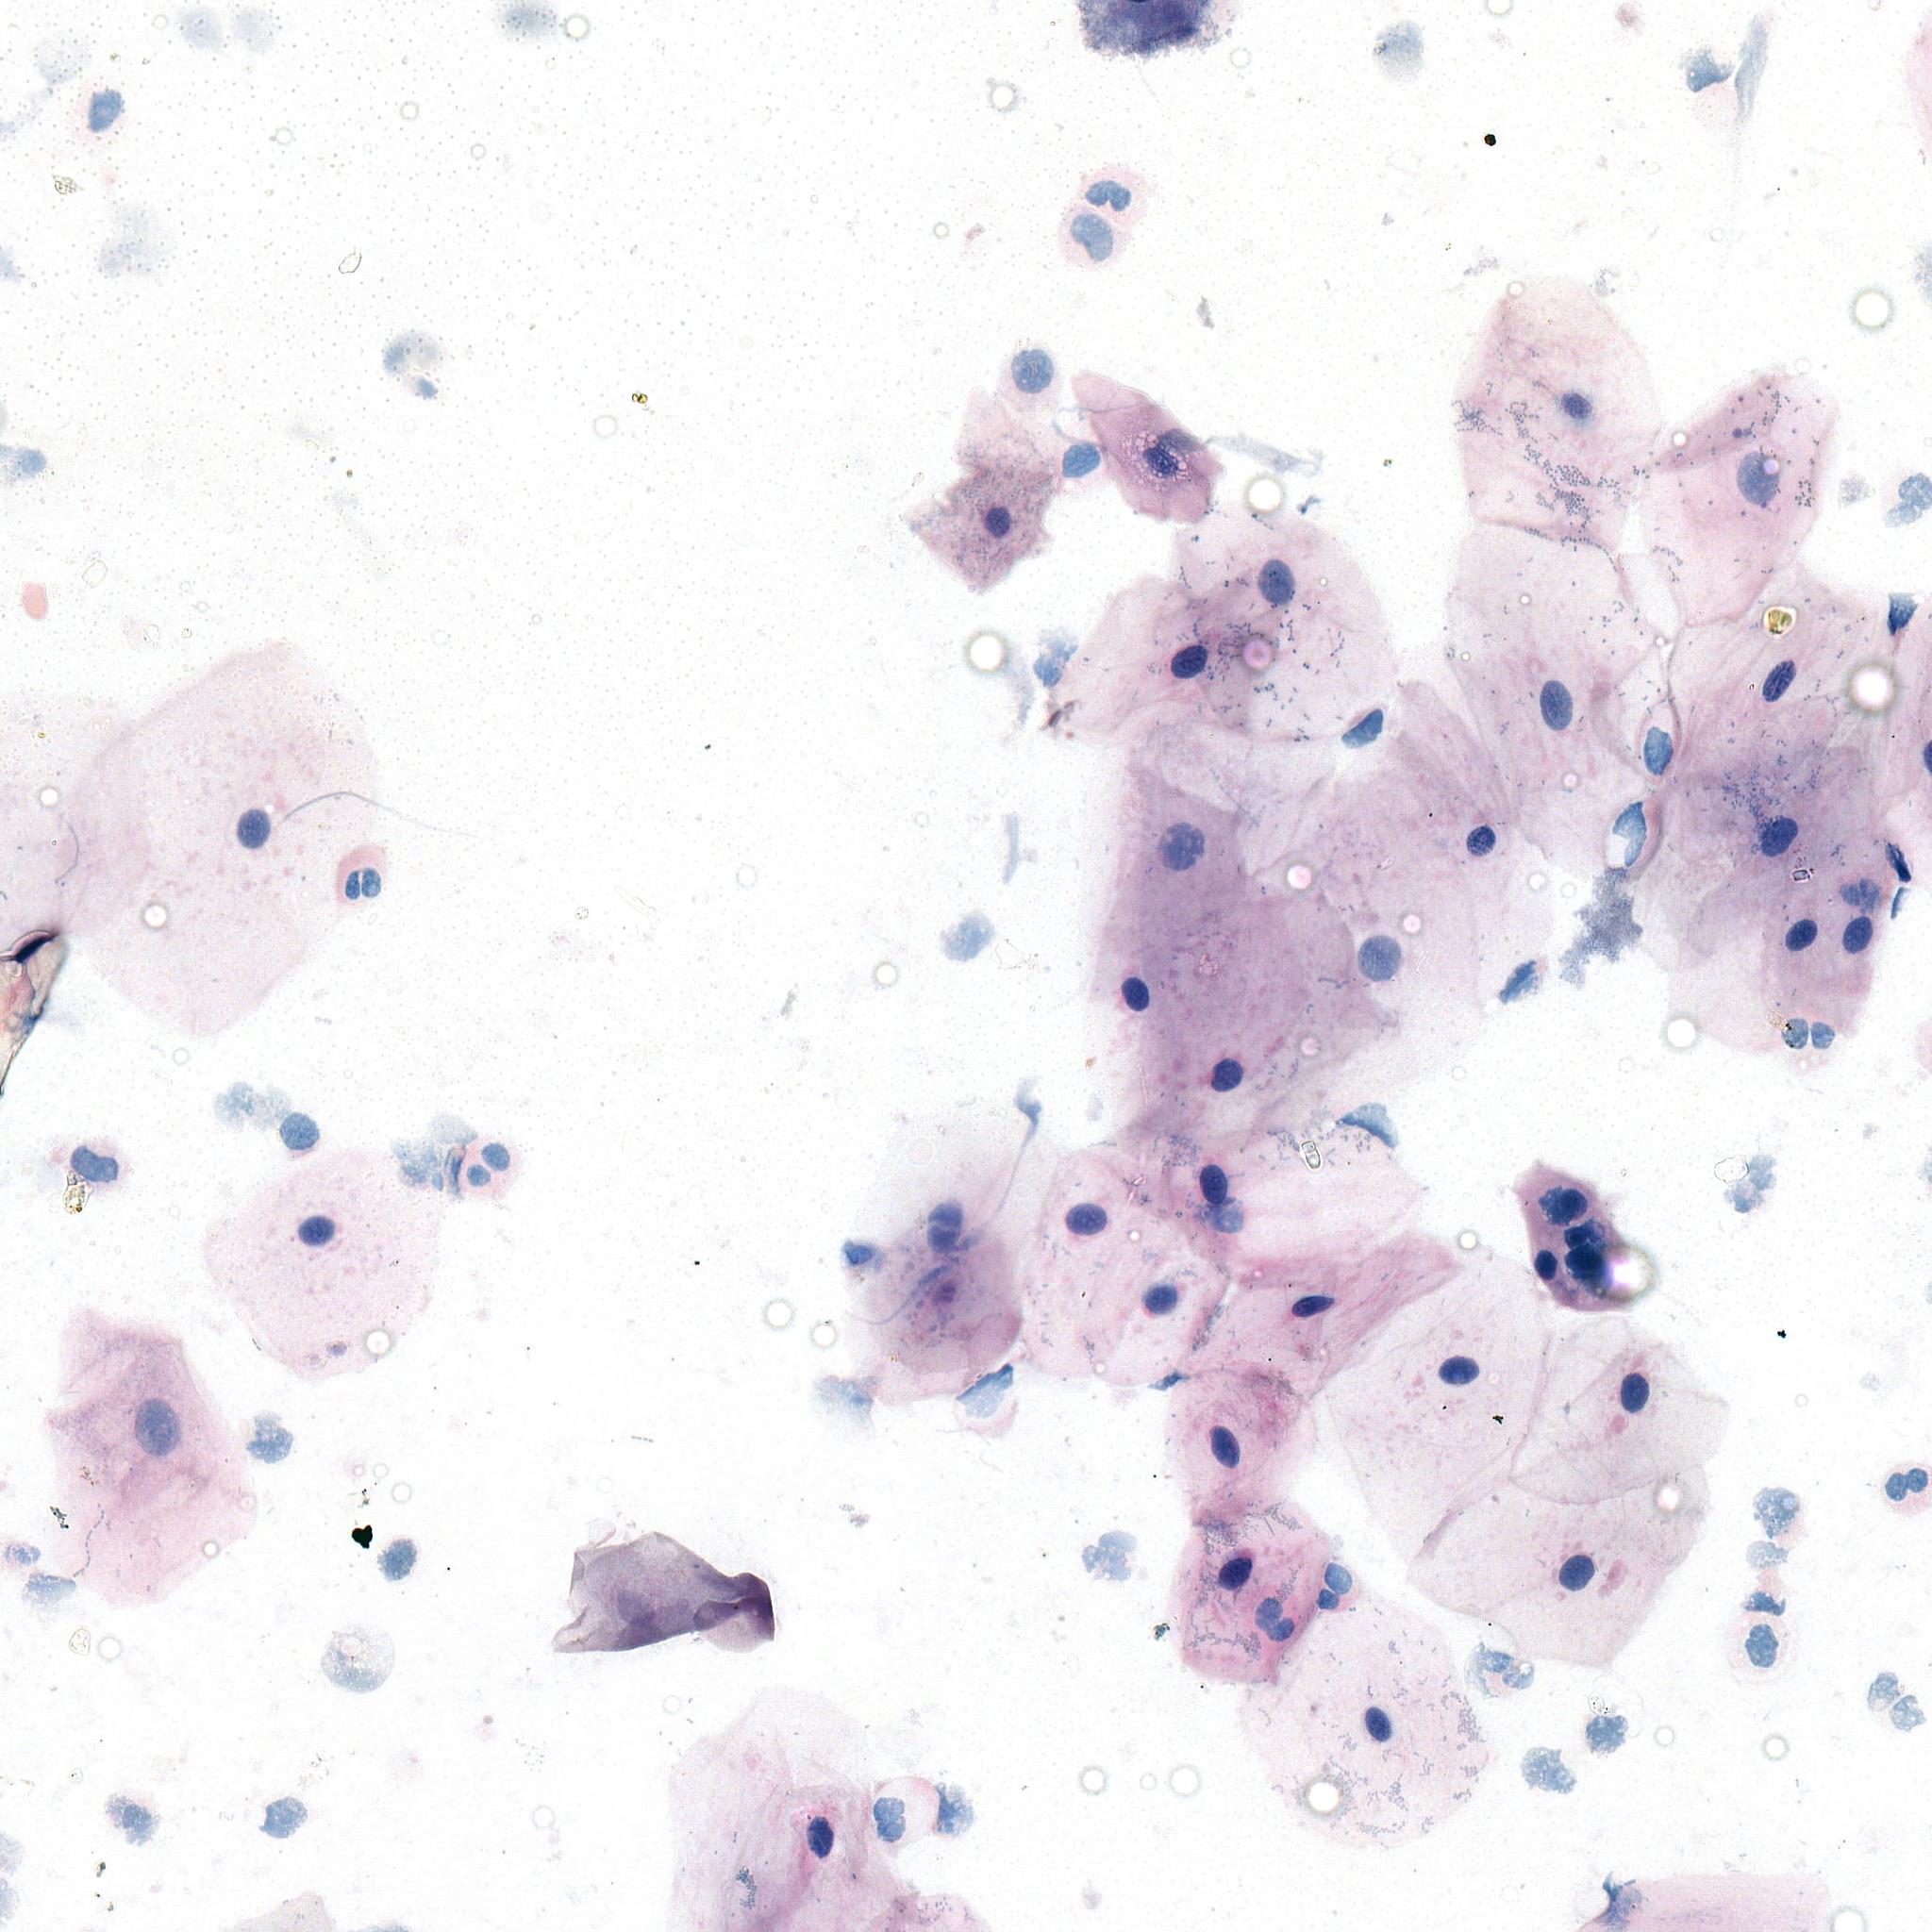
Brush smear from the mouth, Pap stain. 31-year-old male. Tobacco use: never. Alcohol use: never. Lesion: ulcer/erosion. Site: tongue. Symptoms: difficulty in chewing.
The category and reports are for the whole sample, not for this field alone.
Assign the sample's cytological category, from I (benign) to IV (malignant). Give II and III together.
Category II or III: changes from mild to suspicious, short of a definite malignant diagnosis.
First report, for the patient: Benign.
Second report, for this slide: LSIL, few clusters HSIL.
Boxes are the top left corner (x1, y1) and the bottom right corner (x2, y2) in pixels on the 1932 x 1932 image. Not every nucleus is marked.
Nuclei: x1=1071, y1=215, x2=1112, y2=260; x1=1560, y1=391, x2=1591, y2=420; x1=1143, y1=448, x2=1177, y2=476; x1=1737, y1=452, x2=1778, y2=507; x1=984, y1=507, x2=1011, y2=537; x1=1257, y1=559, x2=1294, y2=606; x1=1171, y1=644, x2=1207, y2=678; x1=1762, y1=660, x2=1795, y2=701; x1=1540, y1=680, x2=1573, y2=730; x1=1341, y1=709, x2=1383, y2=747; x1=1644, y1=726, x2=1673, y2=774; x1=237, y1=808, x2=271, y2=848; x1=1760, y1=817, x2=1797, y2=856; x1=1466, y1=825, x2=1495, y2=856; x1=1158, y1=822, x2=1204, y2=871; x1=1785, y1=919, x2=1817, y2=950; x1=1842, y1=916, x2=1873, y2=953; x1=1358, y1=937, x2=1402, y2=980; x1=1122, y1=977, x2=1149, y2=1010; x1=1211, y1=1058, x2=1242, y2=1091; x1=1199, y1=1164, x2=1228, y2=1203; x1=1065, y1=1203, x2=1107, y2=1235; x1=298, y1=1215, x2=335, y2=1245; x1=1142, y1=1283, x2=1178, y2=1314; x1=1291, y1=1294, x2=1334, y2=1317; x1=1439, y1=1356, x2=1479, y2=1384; x1=1620, y1=1373, x2=1649, y2=1412; x1=134, y1=1398, x2=180, y2=1456; x1=1209, y1=1426, x2=1240, y2=1467; x1=1558, y1=1554, x2=1594, y2=1591; x1=1218, y1=1557, x2=1252, y2=1590; x1=1364, y1=1707, x2=1391, y2=1741; x1=807, y1=1816, x2=833, y2=1857